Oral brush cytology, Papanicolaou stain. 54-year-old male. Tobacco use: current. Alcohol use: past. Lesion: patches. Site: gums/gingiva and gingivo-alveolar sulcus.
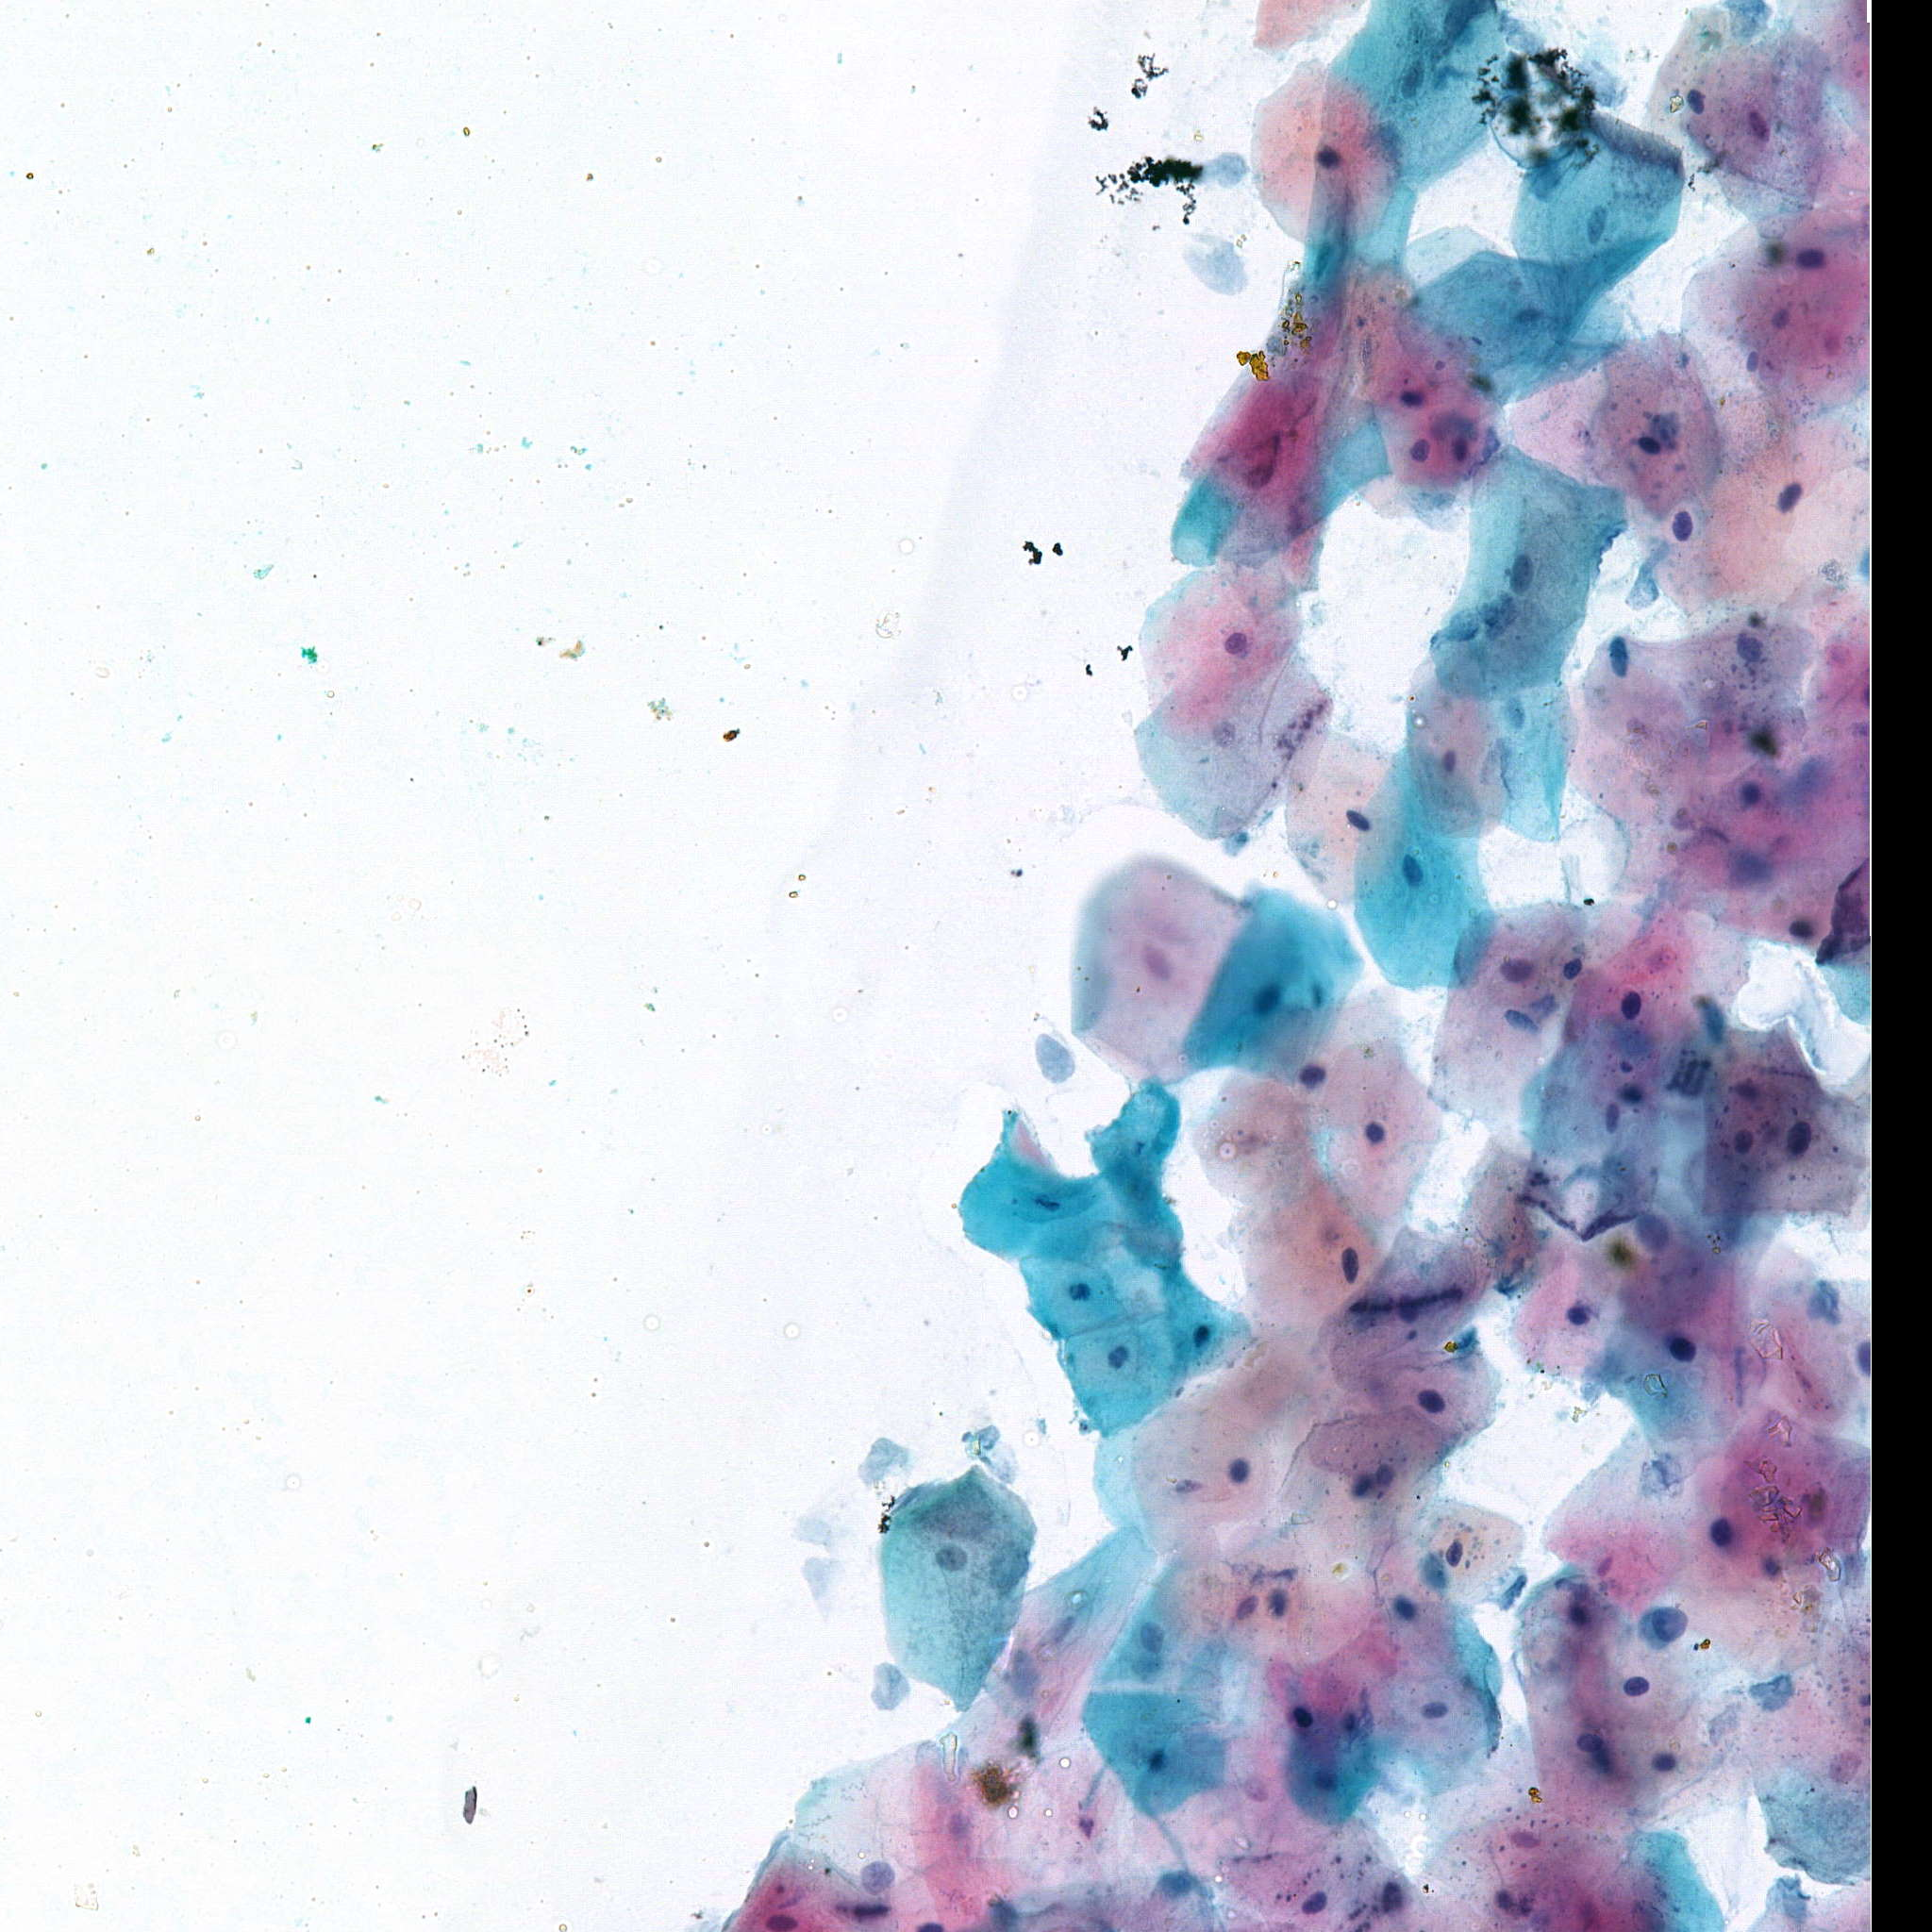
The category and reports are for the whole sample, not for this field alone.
Cytological category of the sample: I of IV, normal or benign squamous epithelial cells, no cytological atypia.
Patient's initial cytology report: Benign oral lesion.
Review of this slide: Normal.
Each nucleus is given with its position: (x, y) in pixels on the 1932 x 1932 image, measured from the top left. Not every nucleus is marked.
Nuclei: (1695, 100); (1328, 158); (1810, 258); (1413, 398); (1650, 445); (1420, 450); (1460, 450); (1789, 498); (1682, 525); (1520, 573); (1236, 644); (1619, 658); (1449, 761); (1358, 820); (1412, 870); (1801, 929); (1572, 969); (1517, 970); (1269, 1000); (1631, 1006); (1311, 1076); (1613, 1118); (1374, 1133); (1800, 1138); (1743, 1142); (1653, 1232); (1350, 1265); (1080, 1291); (1576, 1316); (1201, 1336); (1682, 1349); (1117, 1359); (1431, 1401); (1239, 1470); (1721, 1532); (1454, 1555); (951, 1557); (1277, 1603); (1405, 1608); (1670, 1625); (1636, 1686); (1435, 1710); (1302, 1717); (1590, 1743); (1664, 1762); (879, 1878); (1314, 1902); (783, 1922)